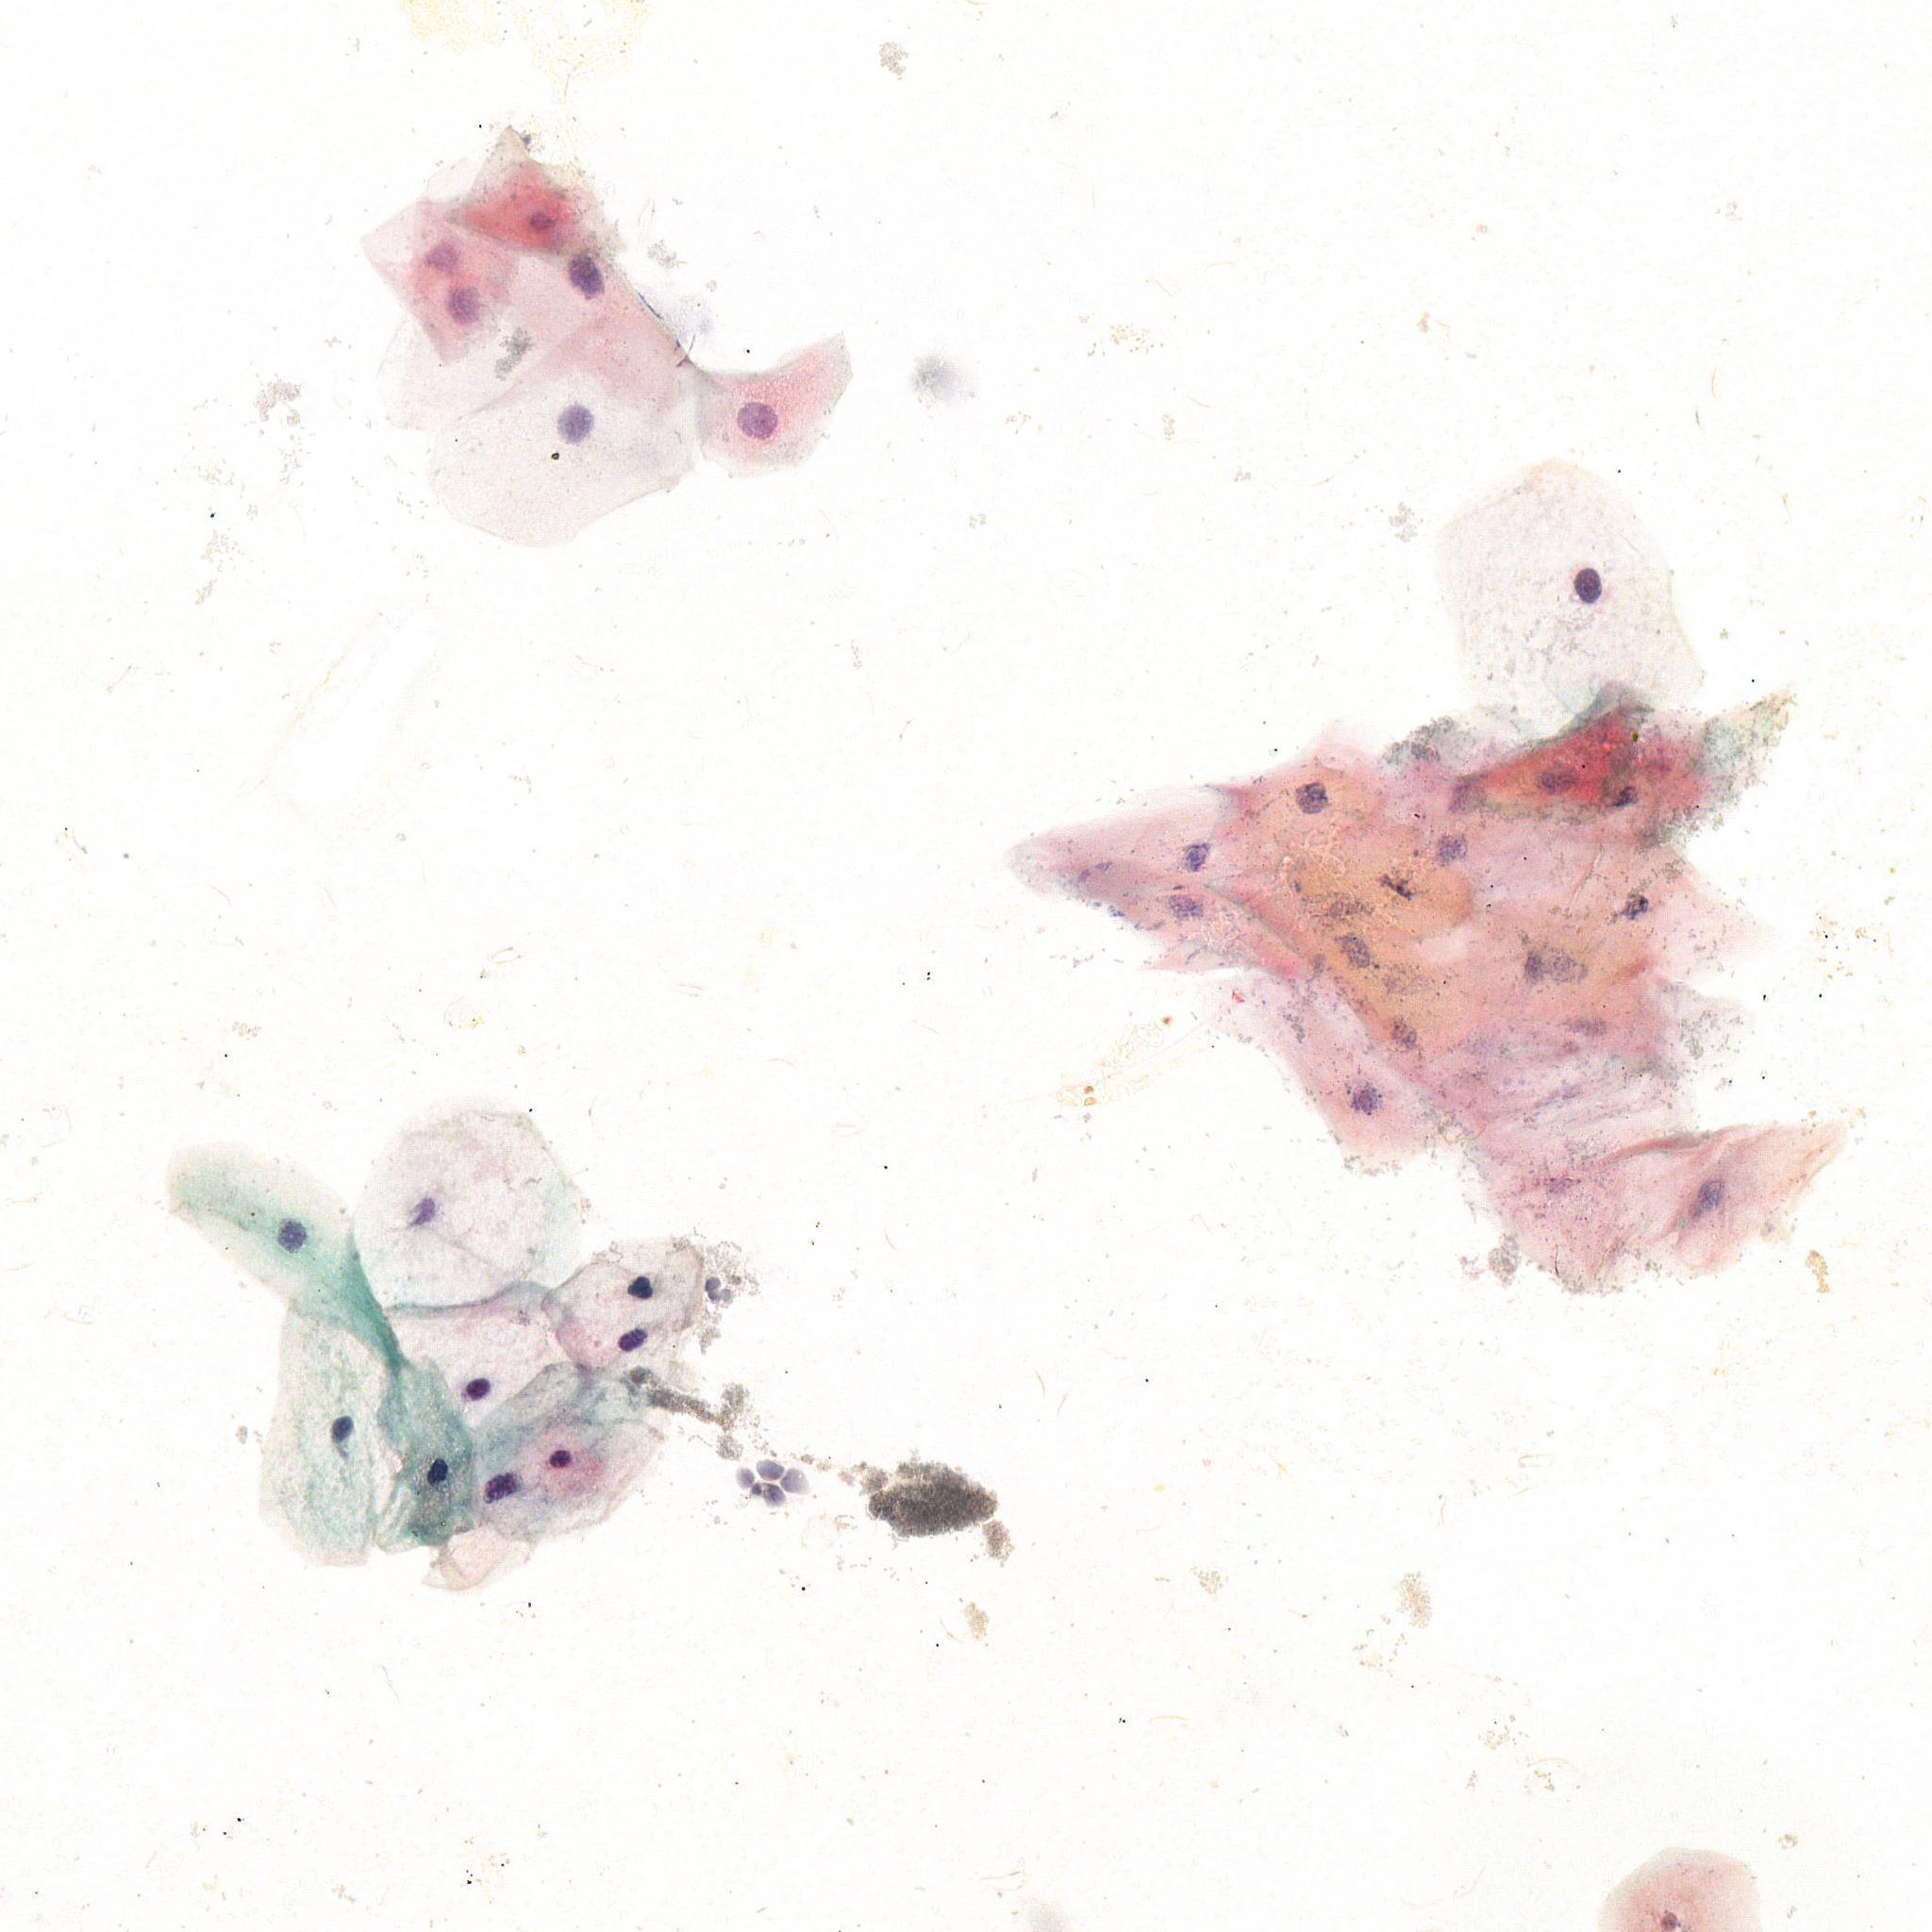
Oral exfoliative cytology (brush sample), Papanicolaou stain.
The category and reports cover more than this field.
Cytological category of the sample: I of IV, normal or benign squamous epithelial cells, no cytological atypia.
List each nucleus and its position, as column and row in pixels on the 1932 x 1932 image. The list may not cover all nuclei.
Nuclei: column 541, row 223; column 446, row 259; column 588, row 276; column 466, row 305; column 757, row 421; column 576, row 425; column 1587, row 586; column 1560, row 780; column 1466, row 798; column 1311, row 799; column 1451, row 851; column 1195, row 858; column 1184, row 907; column 1354, row 951; column 1404, row 1036; column 1366, row 1099; column 1708, row 1198; column 425, row 1211; column 292, row 1236; column 632, row 1340; column 478, row 1389; column 342, row 1430; column 561, row 1459; column 438, row 1472; column 502, row 1488
First report, for the patient: Absence of atypical or abnormal cells.
Second report, for this slide: Normal.